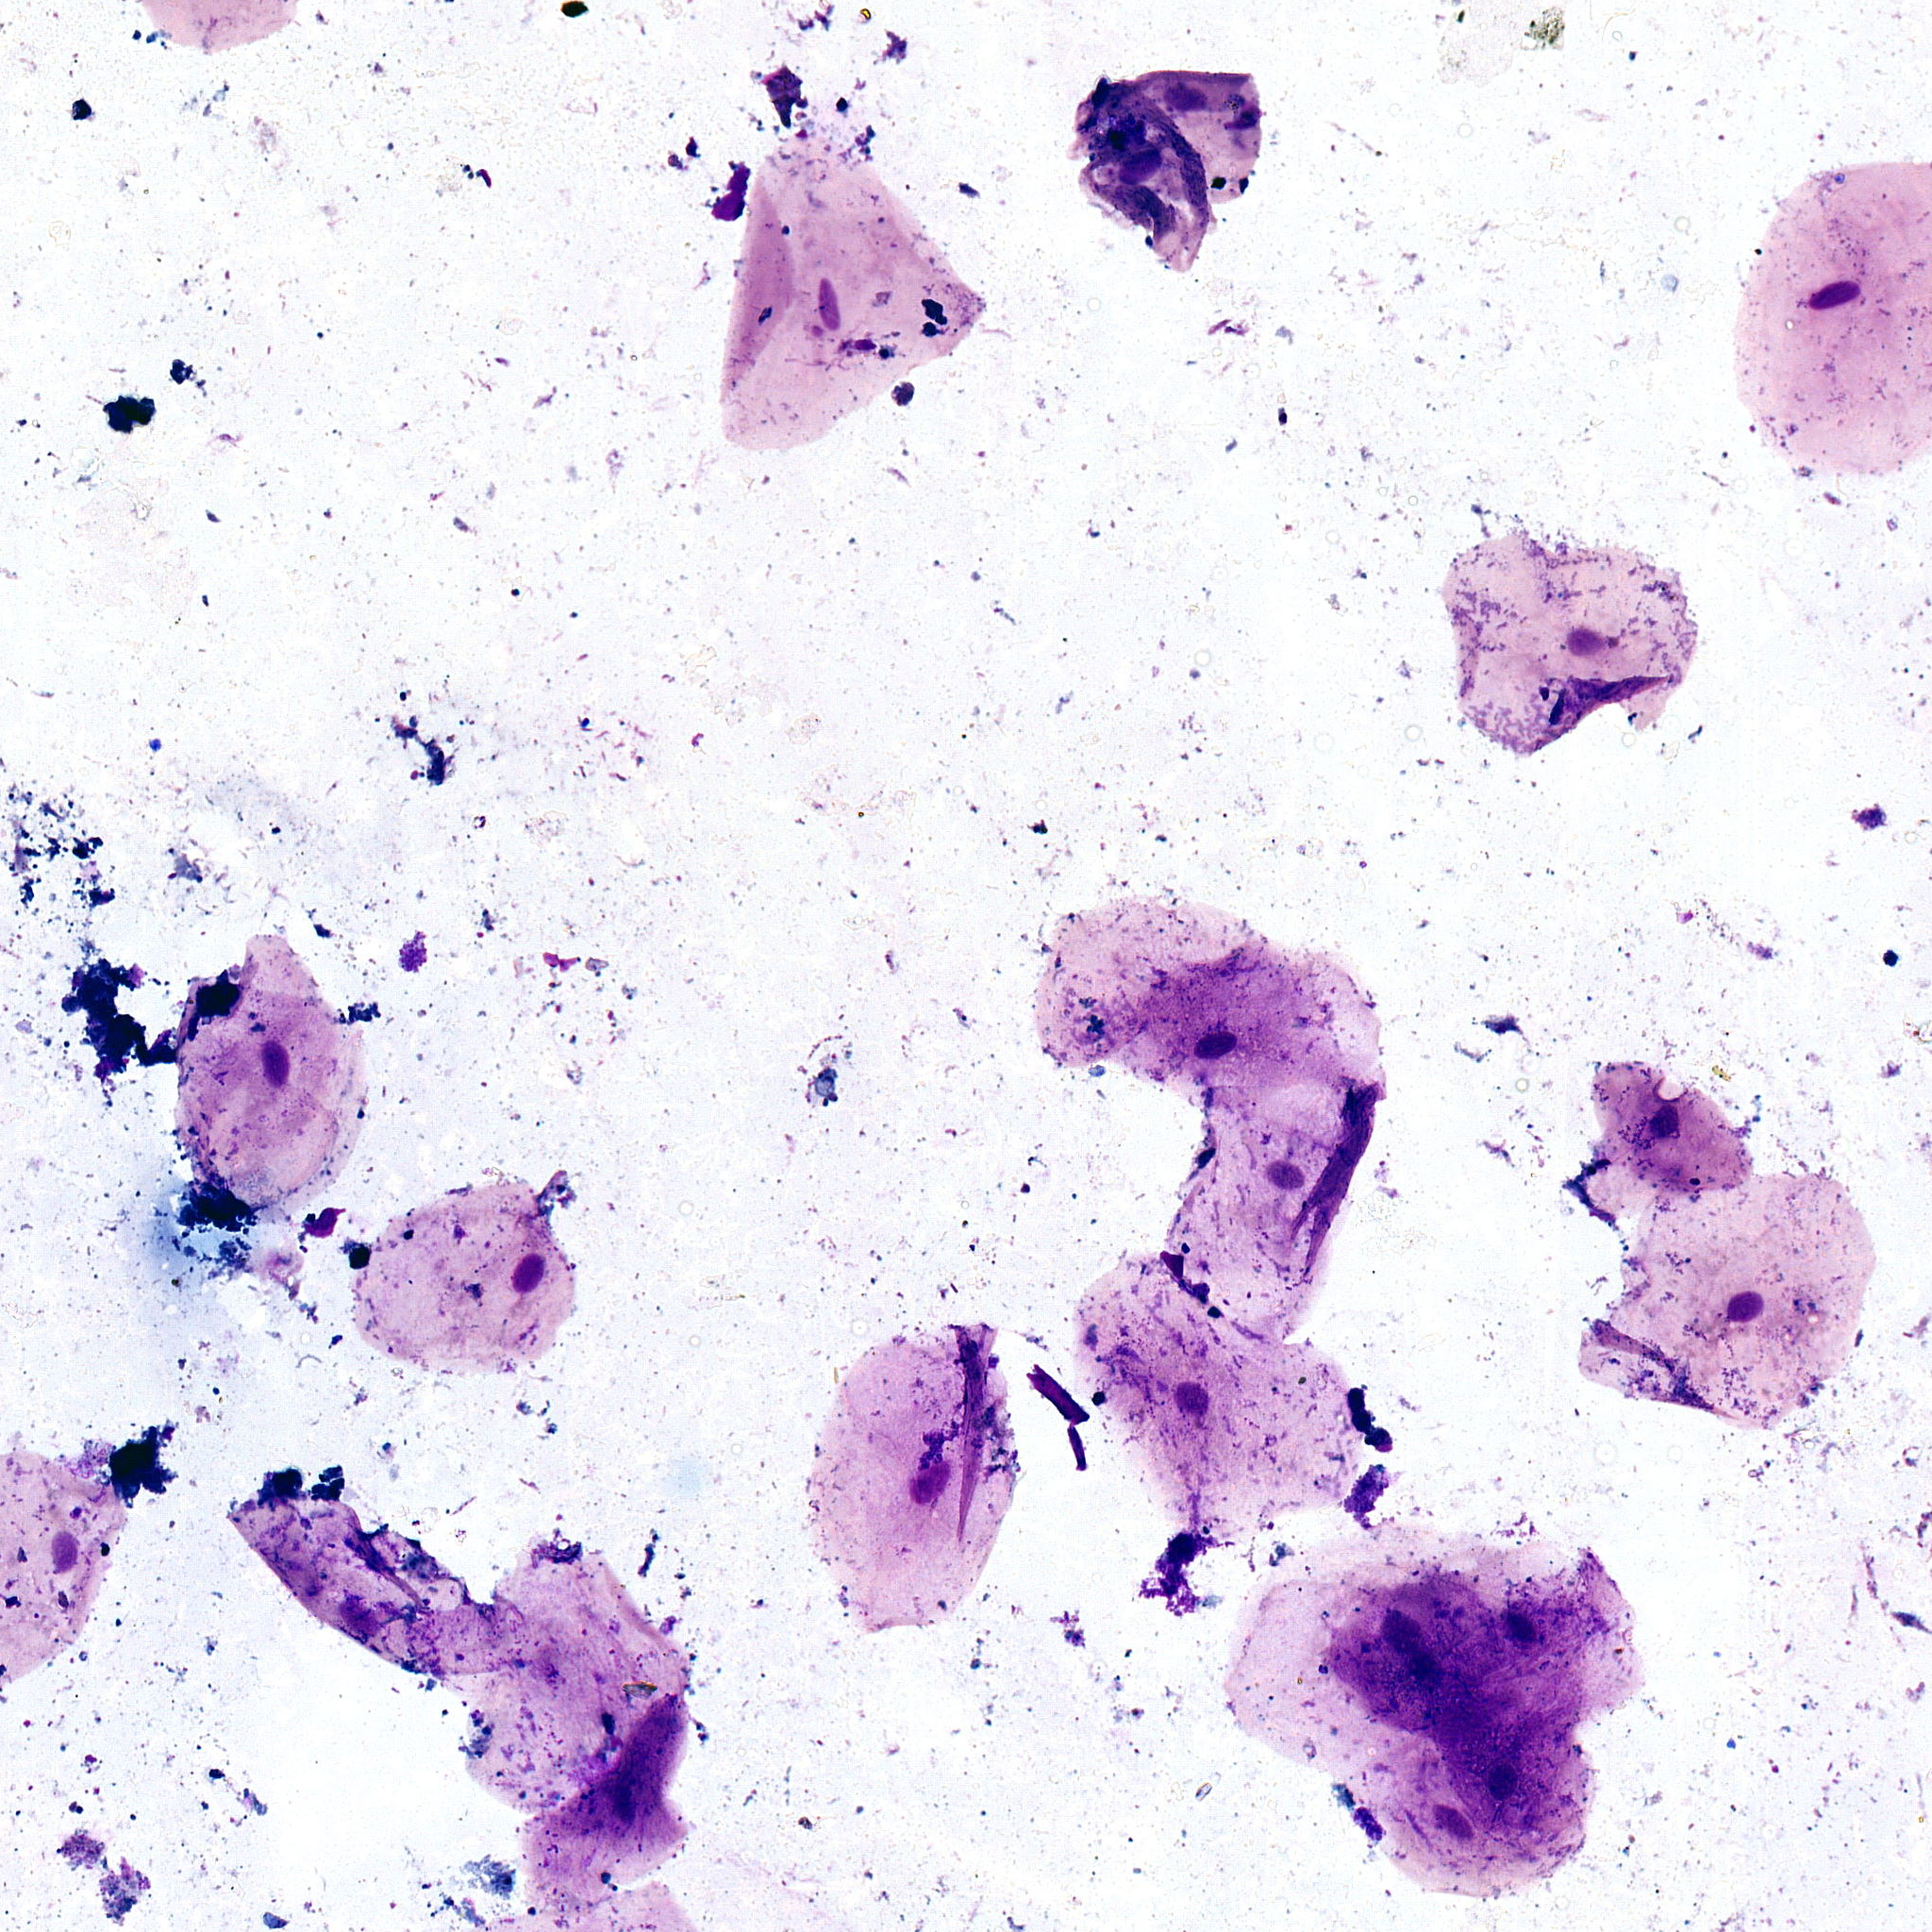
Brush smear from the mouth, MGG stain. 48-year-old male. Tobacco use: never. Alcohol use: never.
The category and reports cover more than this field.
Cytological category of the sample: I of IV, normal or benign squamous epithelial cells, no cytological atypia.
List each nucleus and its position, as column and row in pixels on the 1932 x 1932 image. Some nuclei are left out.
Nuclei: column 1186, row 98; column 1141, row 166; column 1834, row 295; column 830, row 304; column 1589, row 641; column 1216, row 1047; column 276, row 1066; column 1665, row 1120; column 1284, row 1174; column 530, row 1274; column 1746, row 1307; column 1192, row 1399; column 930, row 1482; column 64, row 1552; column 359, row 1618; column 1520, row 1626; column 1400, row 1632; column 1424, row 1665; column 1503, row 1782; column 1452, row 1823
Patient's initial cytology report: Normal.
Review of this slide: NILM.